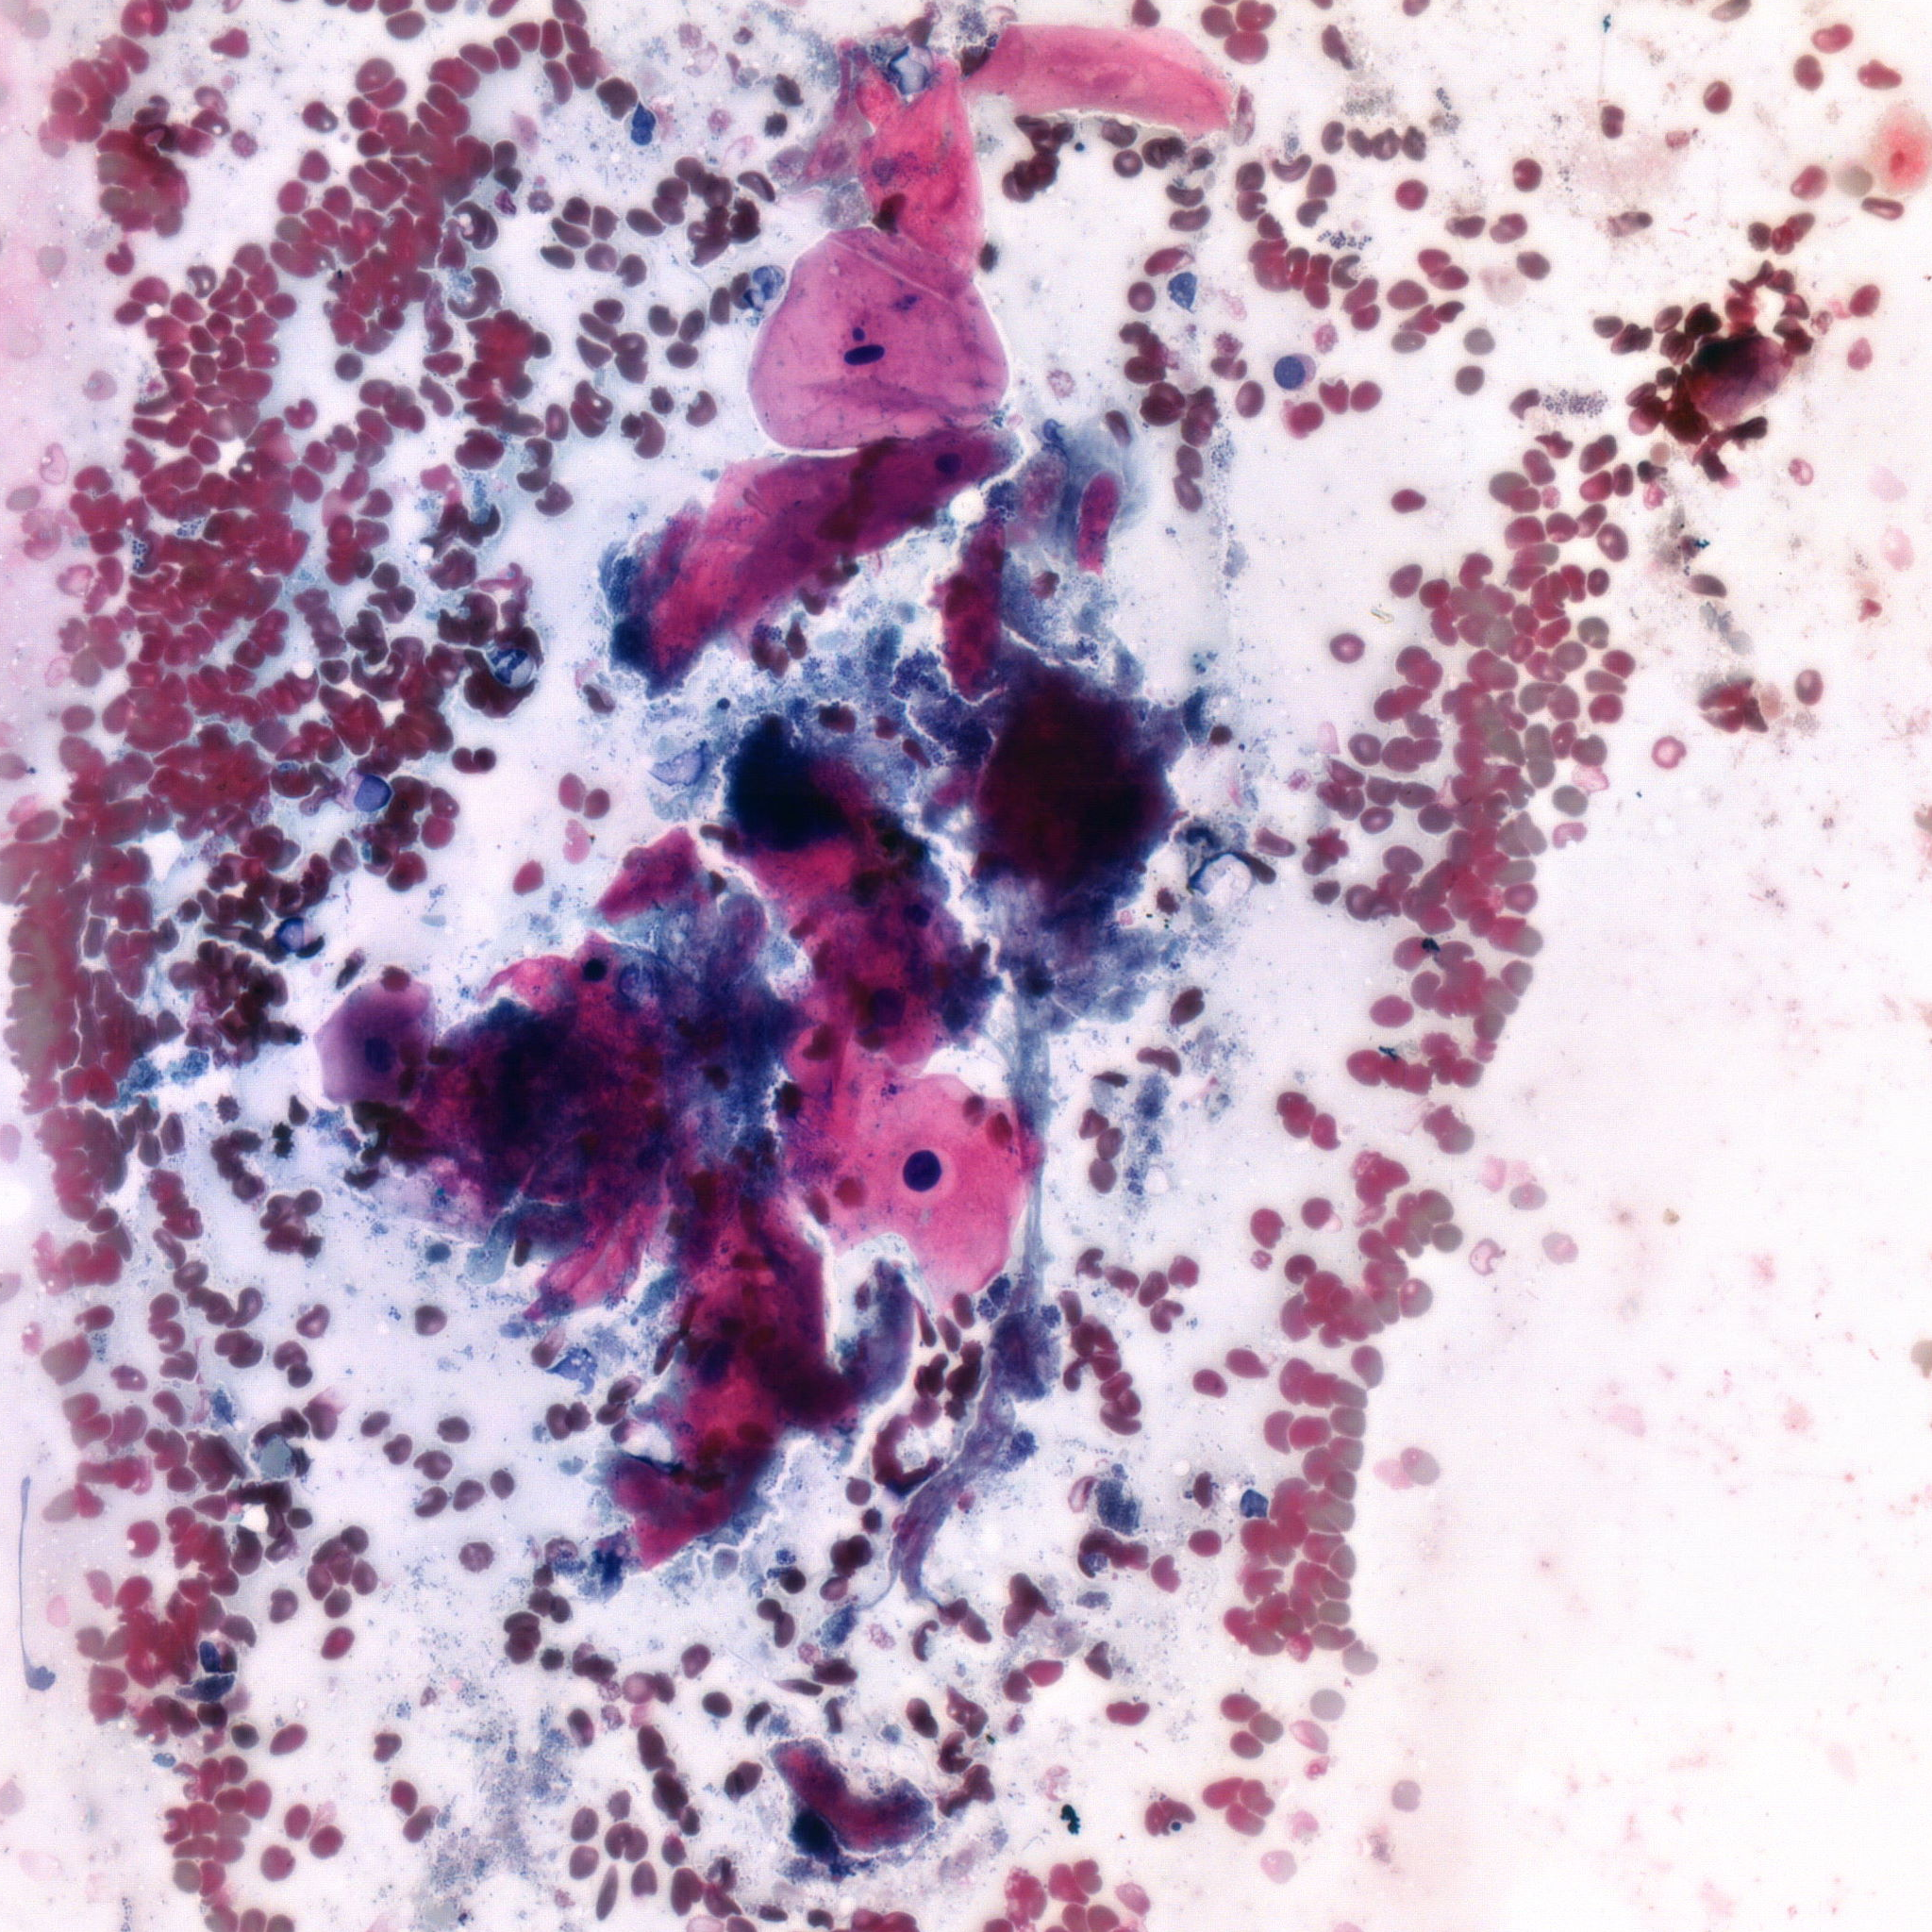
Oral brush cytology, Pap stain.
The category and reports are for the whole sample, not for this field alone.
The sample was graded category IV on a scale from I to IV: malignant cells with marked atypia.
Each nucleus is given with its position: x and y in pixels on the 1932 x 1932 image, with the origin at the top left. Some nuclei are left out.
Nuclei: x=893, y=207; x=864, y=355; x=948, y=464; x=868, y=889; x=595, y=970; x=887, y=1008; x=379, y=1054; x=716, y=1075; x=922, y=1171; x=716, y=1363
Patient's initial cytology report: Squamous cell carcinoma (malignant).
Review of this slide: Few malignant cells; SCC.